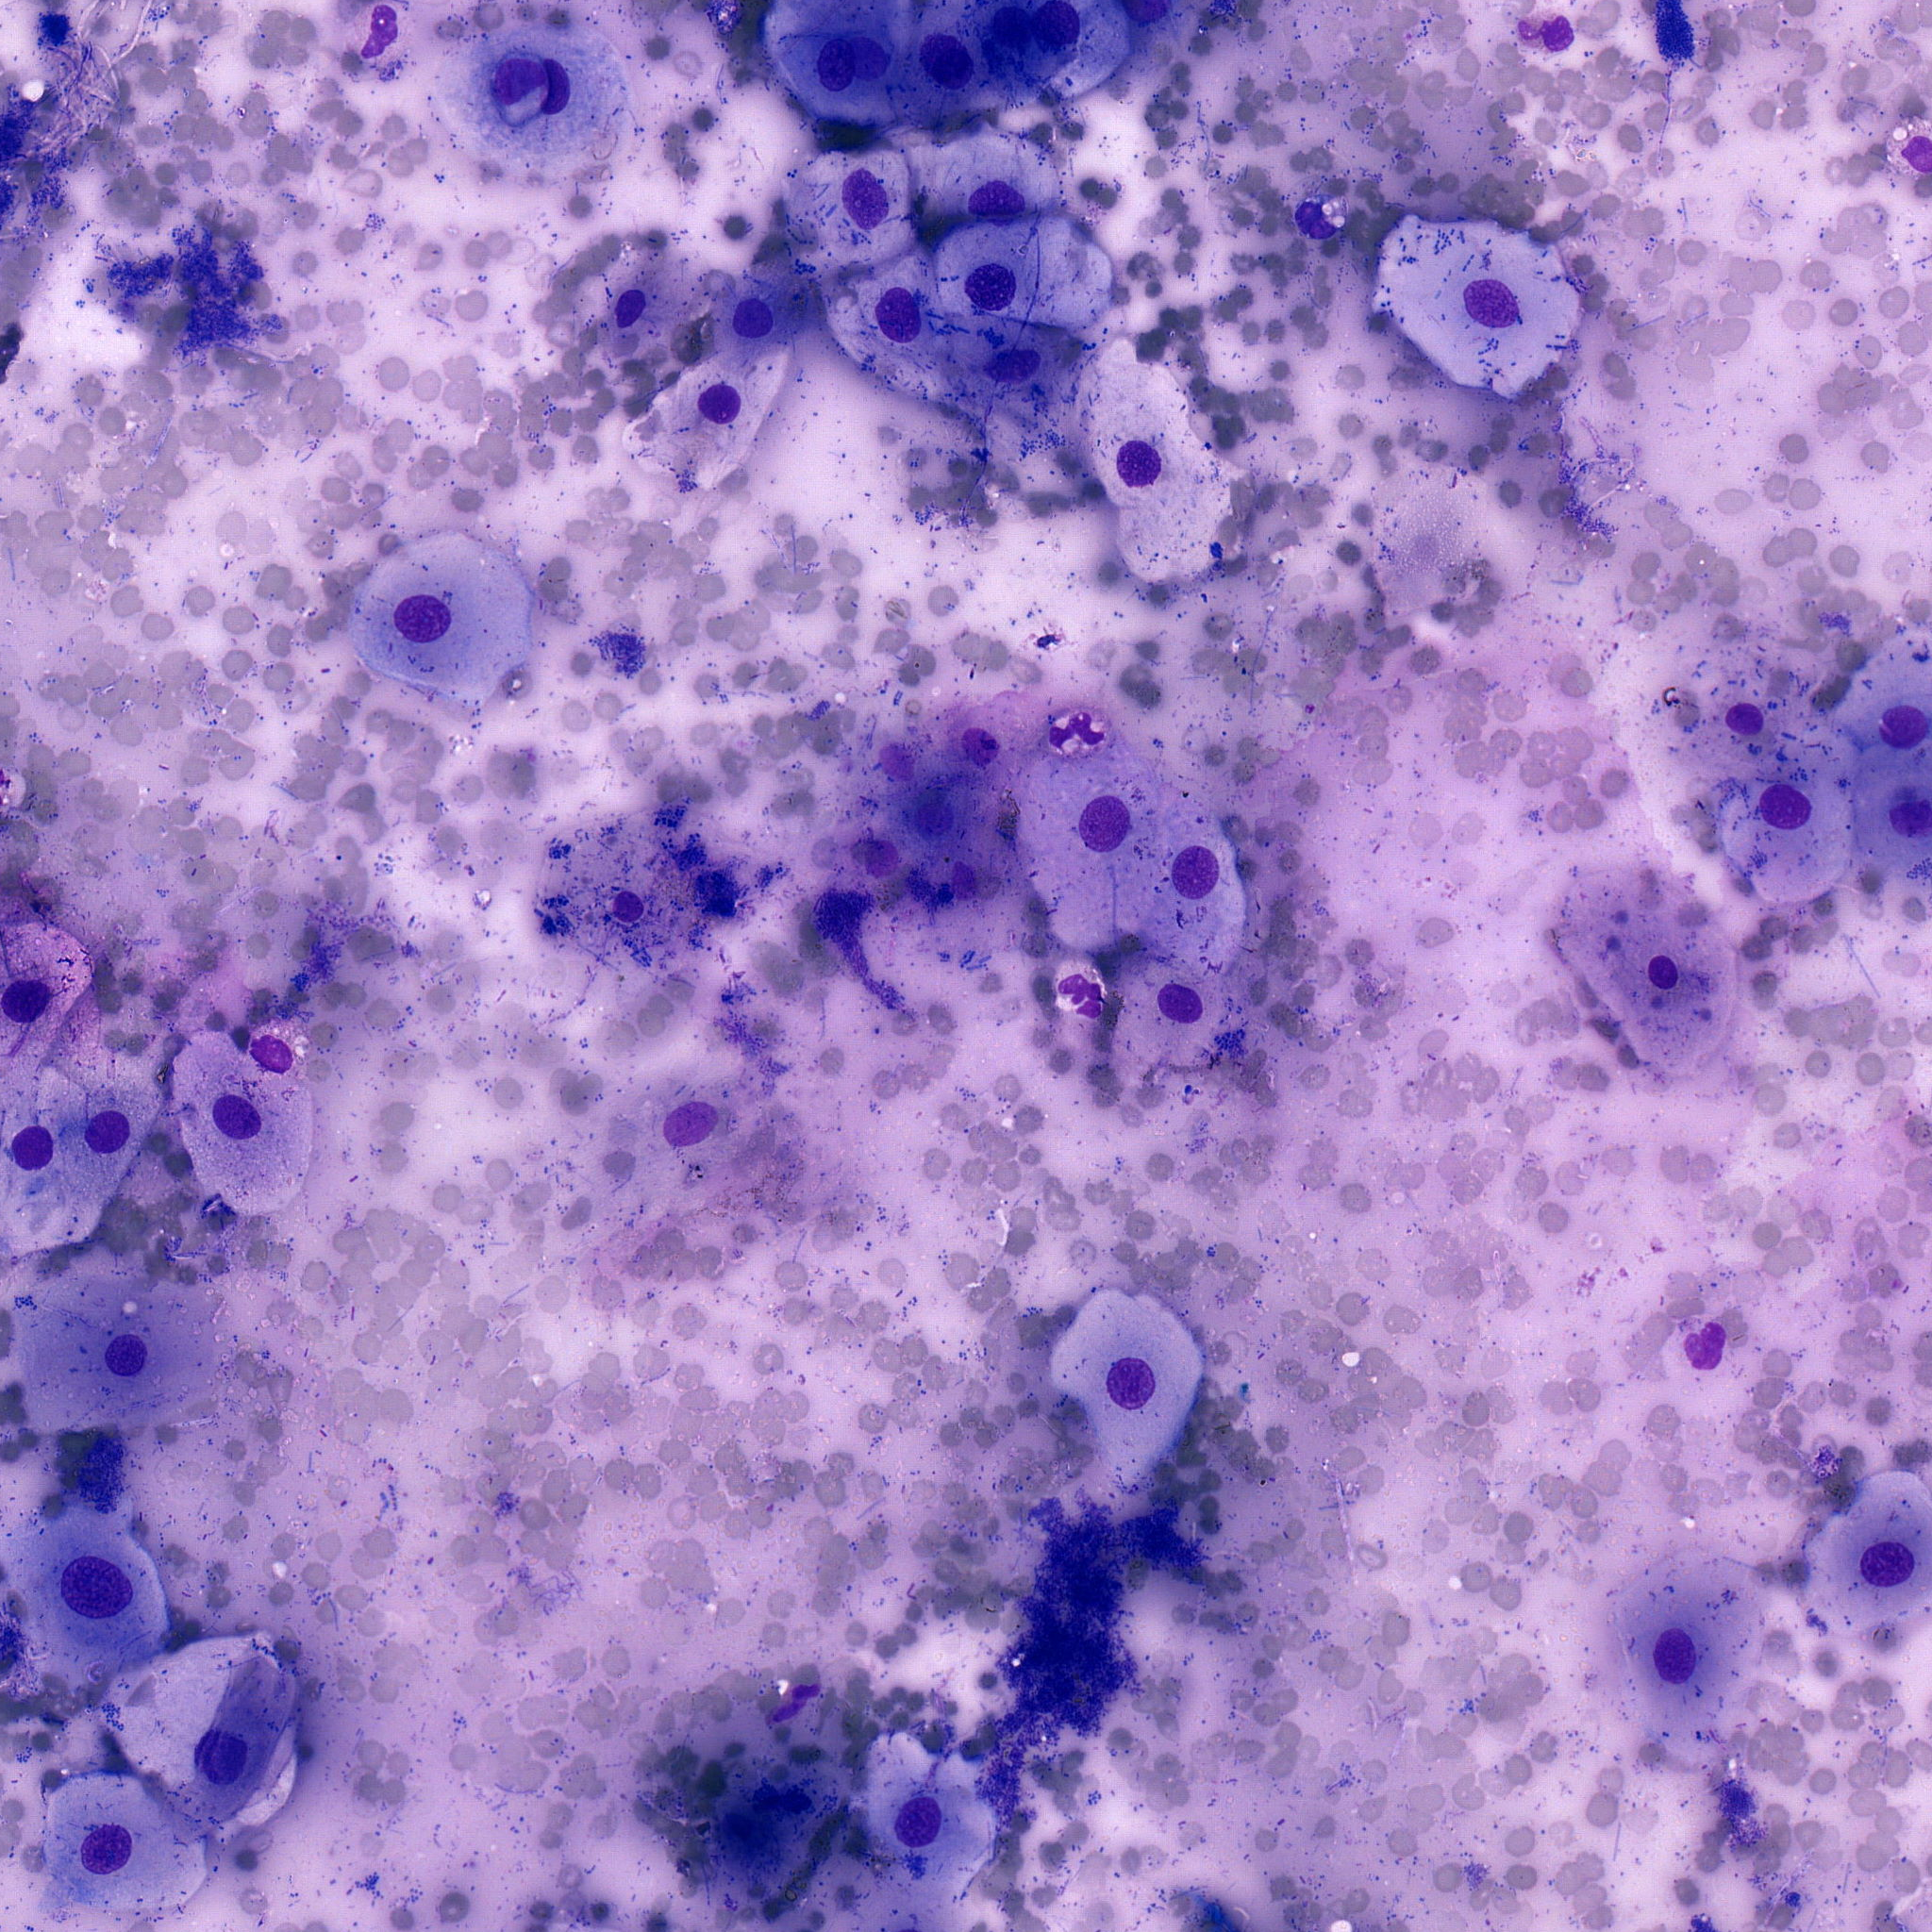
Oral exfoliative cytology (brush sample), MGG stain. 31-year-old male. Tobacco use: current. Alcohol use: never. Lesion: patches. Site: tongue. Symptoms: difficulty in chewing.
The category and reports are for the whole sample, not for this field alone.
Cytological category of the sample: I of IV, normal or benign squamous epithelial cells, no cytological atypia.
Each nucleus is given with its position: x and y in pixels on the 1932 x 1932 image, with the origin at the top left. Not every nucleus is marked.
Nuclei: x=1056, y=24; x=1011, y=28; x=873, y=58; x=945, y=61; x=837, y=65; x=521, y=82; x=1914, y=153; x=864, y=198; x=996, y=199; x=990, y=288; x=1491, y=303; x=630, y=308; x=897, y=314; x=752, y=317; x=1013, y=365; x=718, y=403; x=1138, y=463; x=421, y=618; x=1743, y=719; x=1903, y=726; x=980, y=747; x=896, y=761; x=1784, y=806; x=932, y=811; x=1909, y=818; x=1103, y=823; x=875, y=854; x=1194, y=872; x=965, y=879; x=628, y=907; x=1662, y=972; x=25, y=1002; x=1179, y=1002; x=272, y=1054; x=236, y=1116; x=689, y=1124; x=107, y=1131; x=31, y=1147; x=125, y=1354; x=1130, y=1383; x=1886, y=1564; x=96, y=1587; x=1674, y=1655; x=220, y=1756; x=917, y=1821; x=105, y=1848
Patient's initial cytology report: Normal.
Review of this slide: NILM (glandular cells).